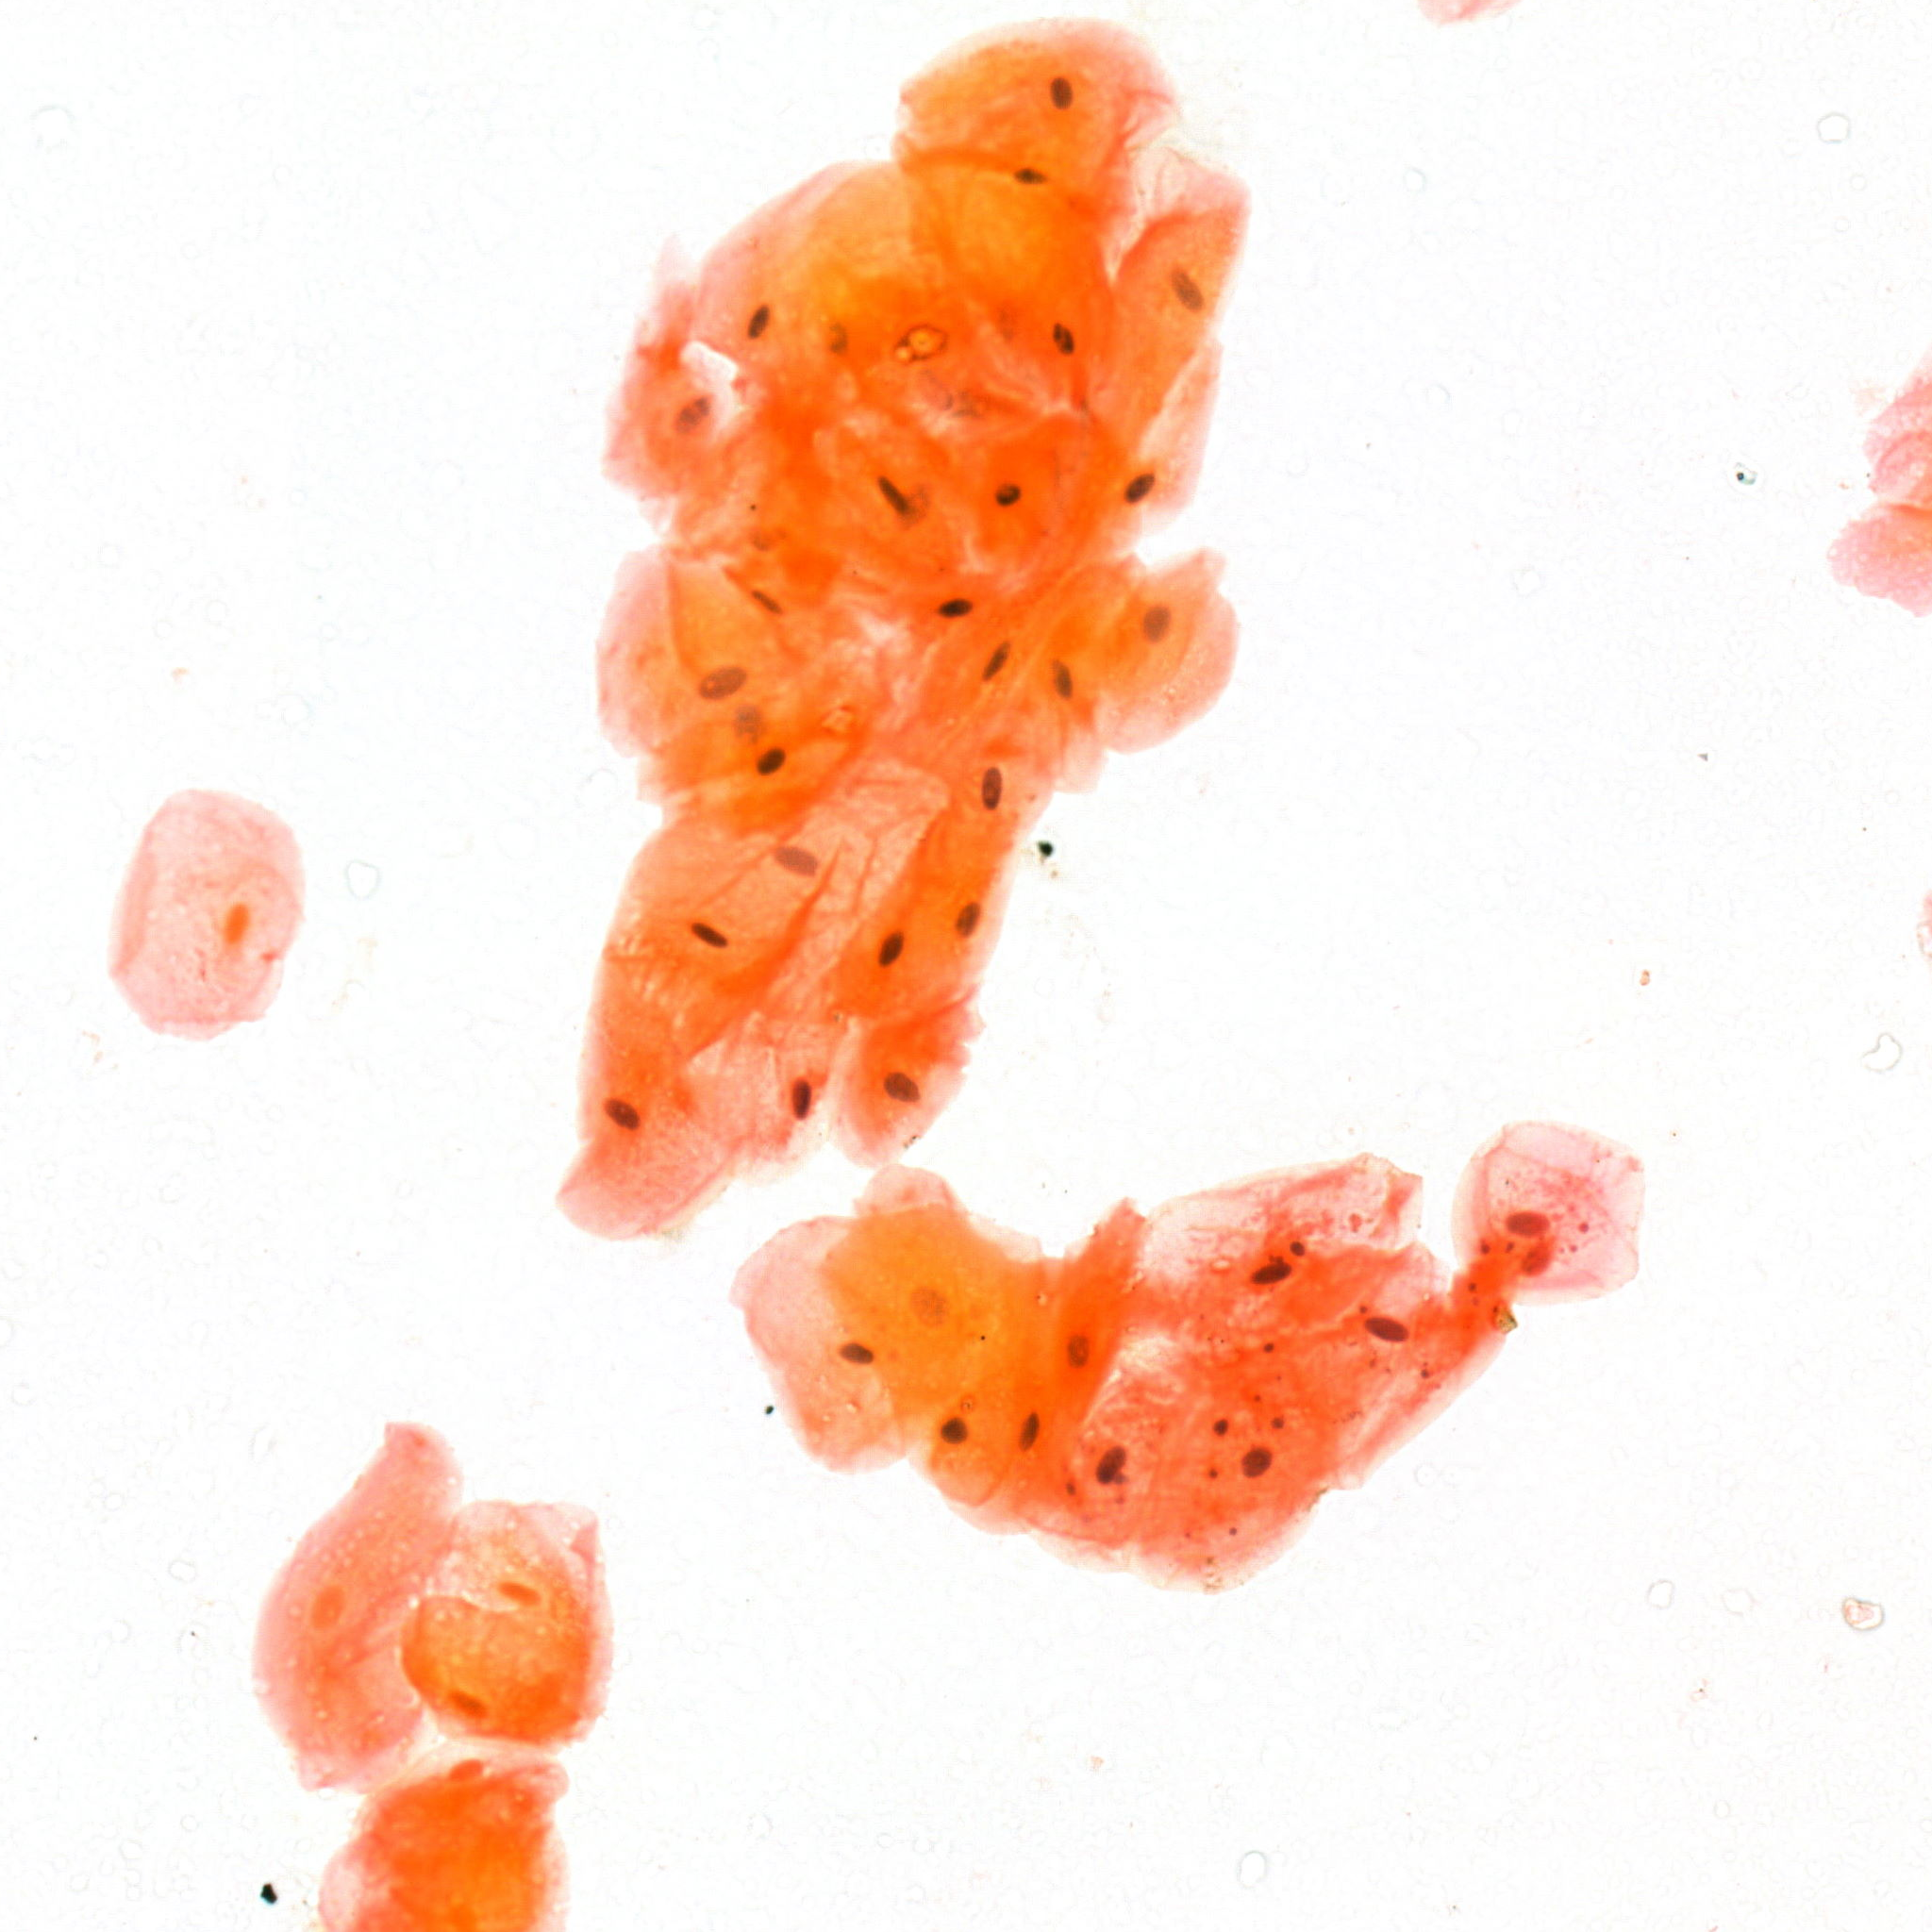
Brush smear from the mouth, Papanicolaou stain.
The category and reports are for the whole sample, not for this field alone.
Sample category I (scale I to IV): benign squamous cells without atypia.
First report, for the patient: Normal.
Second report, for this slide: Normal, stain not good.
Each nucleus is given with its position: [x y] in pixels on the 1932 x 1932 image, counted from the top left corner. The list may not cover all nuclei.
Nuclei: [1061 93]; [1030 175]; [1188 291]; [758 322]; [1063 338]; [1140 488]; [1008 494]; [955 608]; [1157 623]; [996 661]; [1062 680]; [723 683]; [749 724]; [771 761]; [992 788]; [796 860]; [969 919]; [708 934]; [891 949]; [901 1087]; [802 1099]; [622 1114]; [1528 1224]; [1271 1271]; [928 1307]; [1386 1329]; [1078 1351]; [856 1353]; [954 1430]; [1029 1432]; [1257 1462]; [1110 1465]